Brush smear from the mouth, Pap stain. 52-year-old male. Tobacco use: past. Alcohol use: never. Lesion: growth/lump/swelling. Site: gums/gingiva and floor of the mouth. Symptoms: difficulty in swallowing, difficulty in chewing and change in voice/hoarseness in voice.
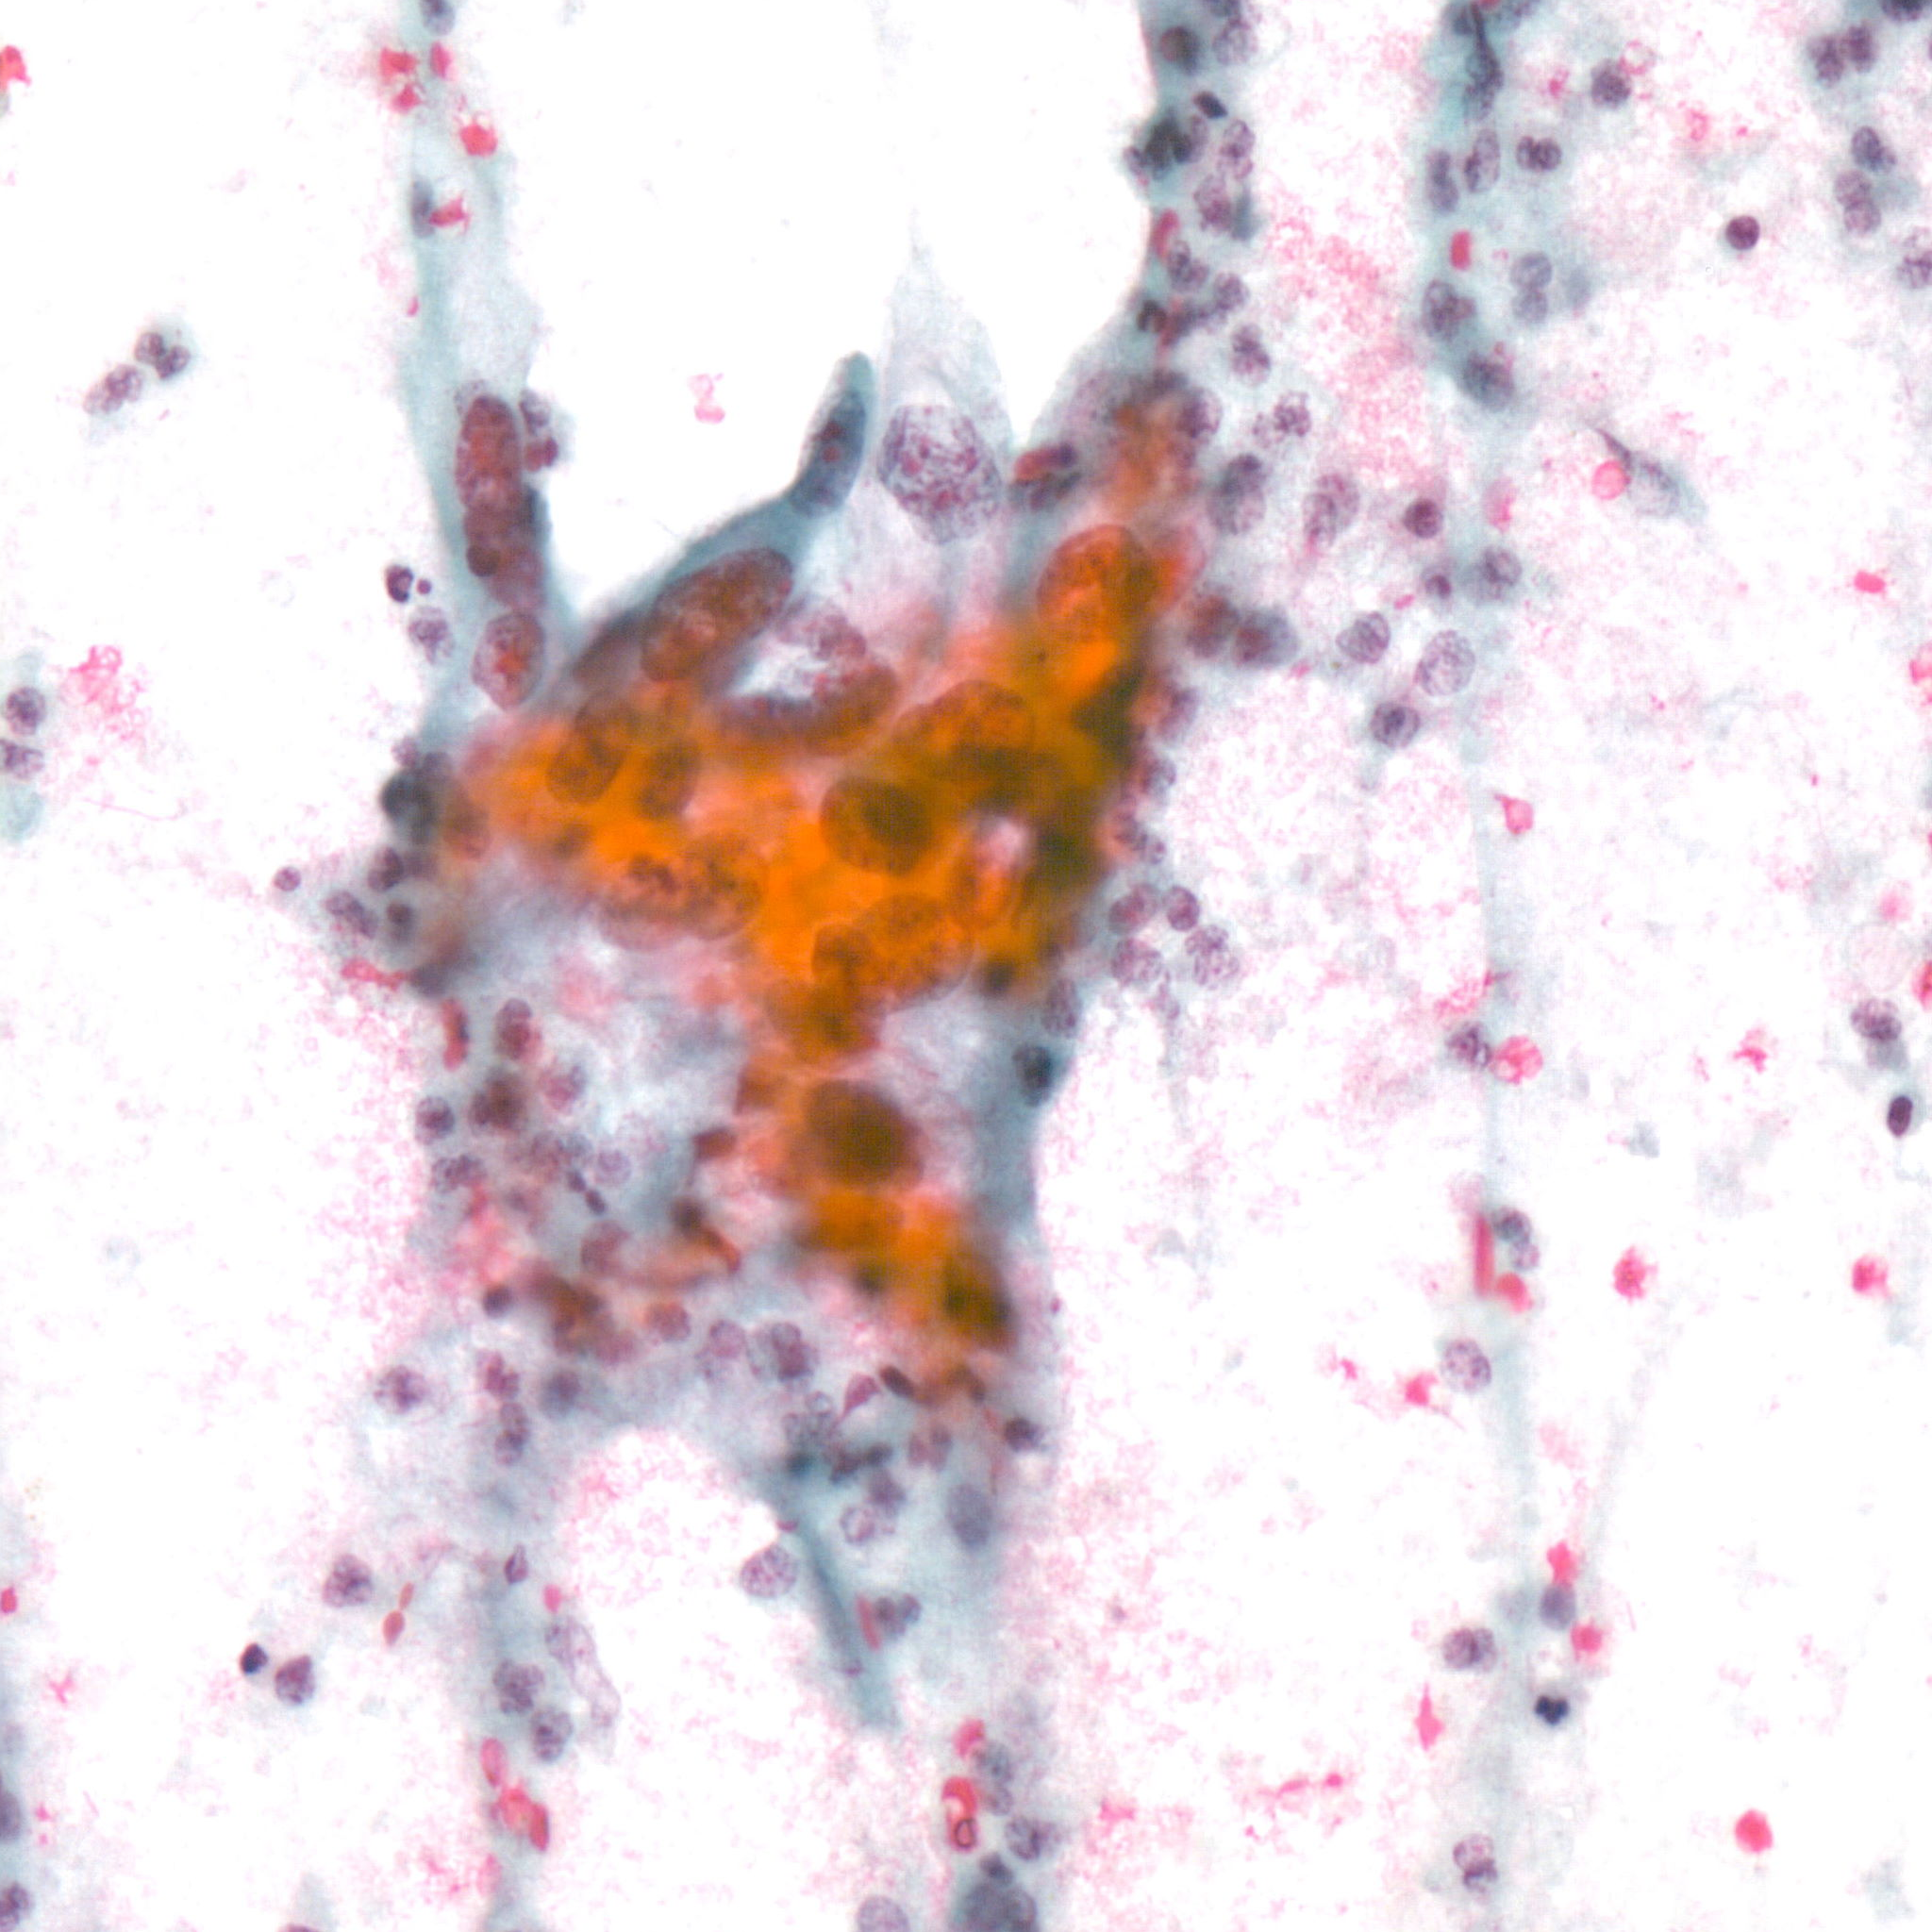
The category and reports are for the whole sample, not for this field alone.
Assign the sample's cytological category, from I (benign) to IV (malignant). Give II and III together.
Category IV: malignant cells with marked atypia.
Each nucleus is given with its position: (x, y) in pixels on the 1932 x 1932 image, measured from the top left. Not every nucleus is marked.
Nuclei: (830, 444); (929, 454); (487, 455); (504, 564); (1095, 583); (716, 615); (506, 662); (965, 730); (591, 749); (665, 778); (873, 825); (983, 878); (724, 888); (639, 908); (908, 950); (817, 1027)
First report, for the patient: Squamous cell carcinoma.
Second report, for this slide: Cell scant, binucleation, crumpled chromatin visible; SCC.